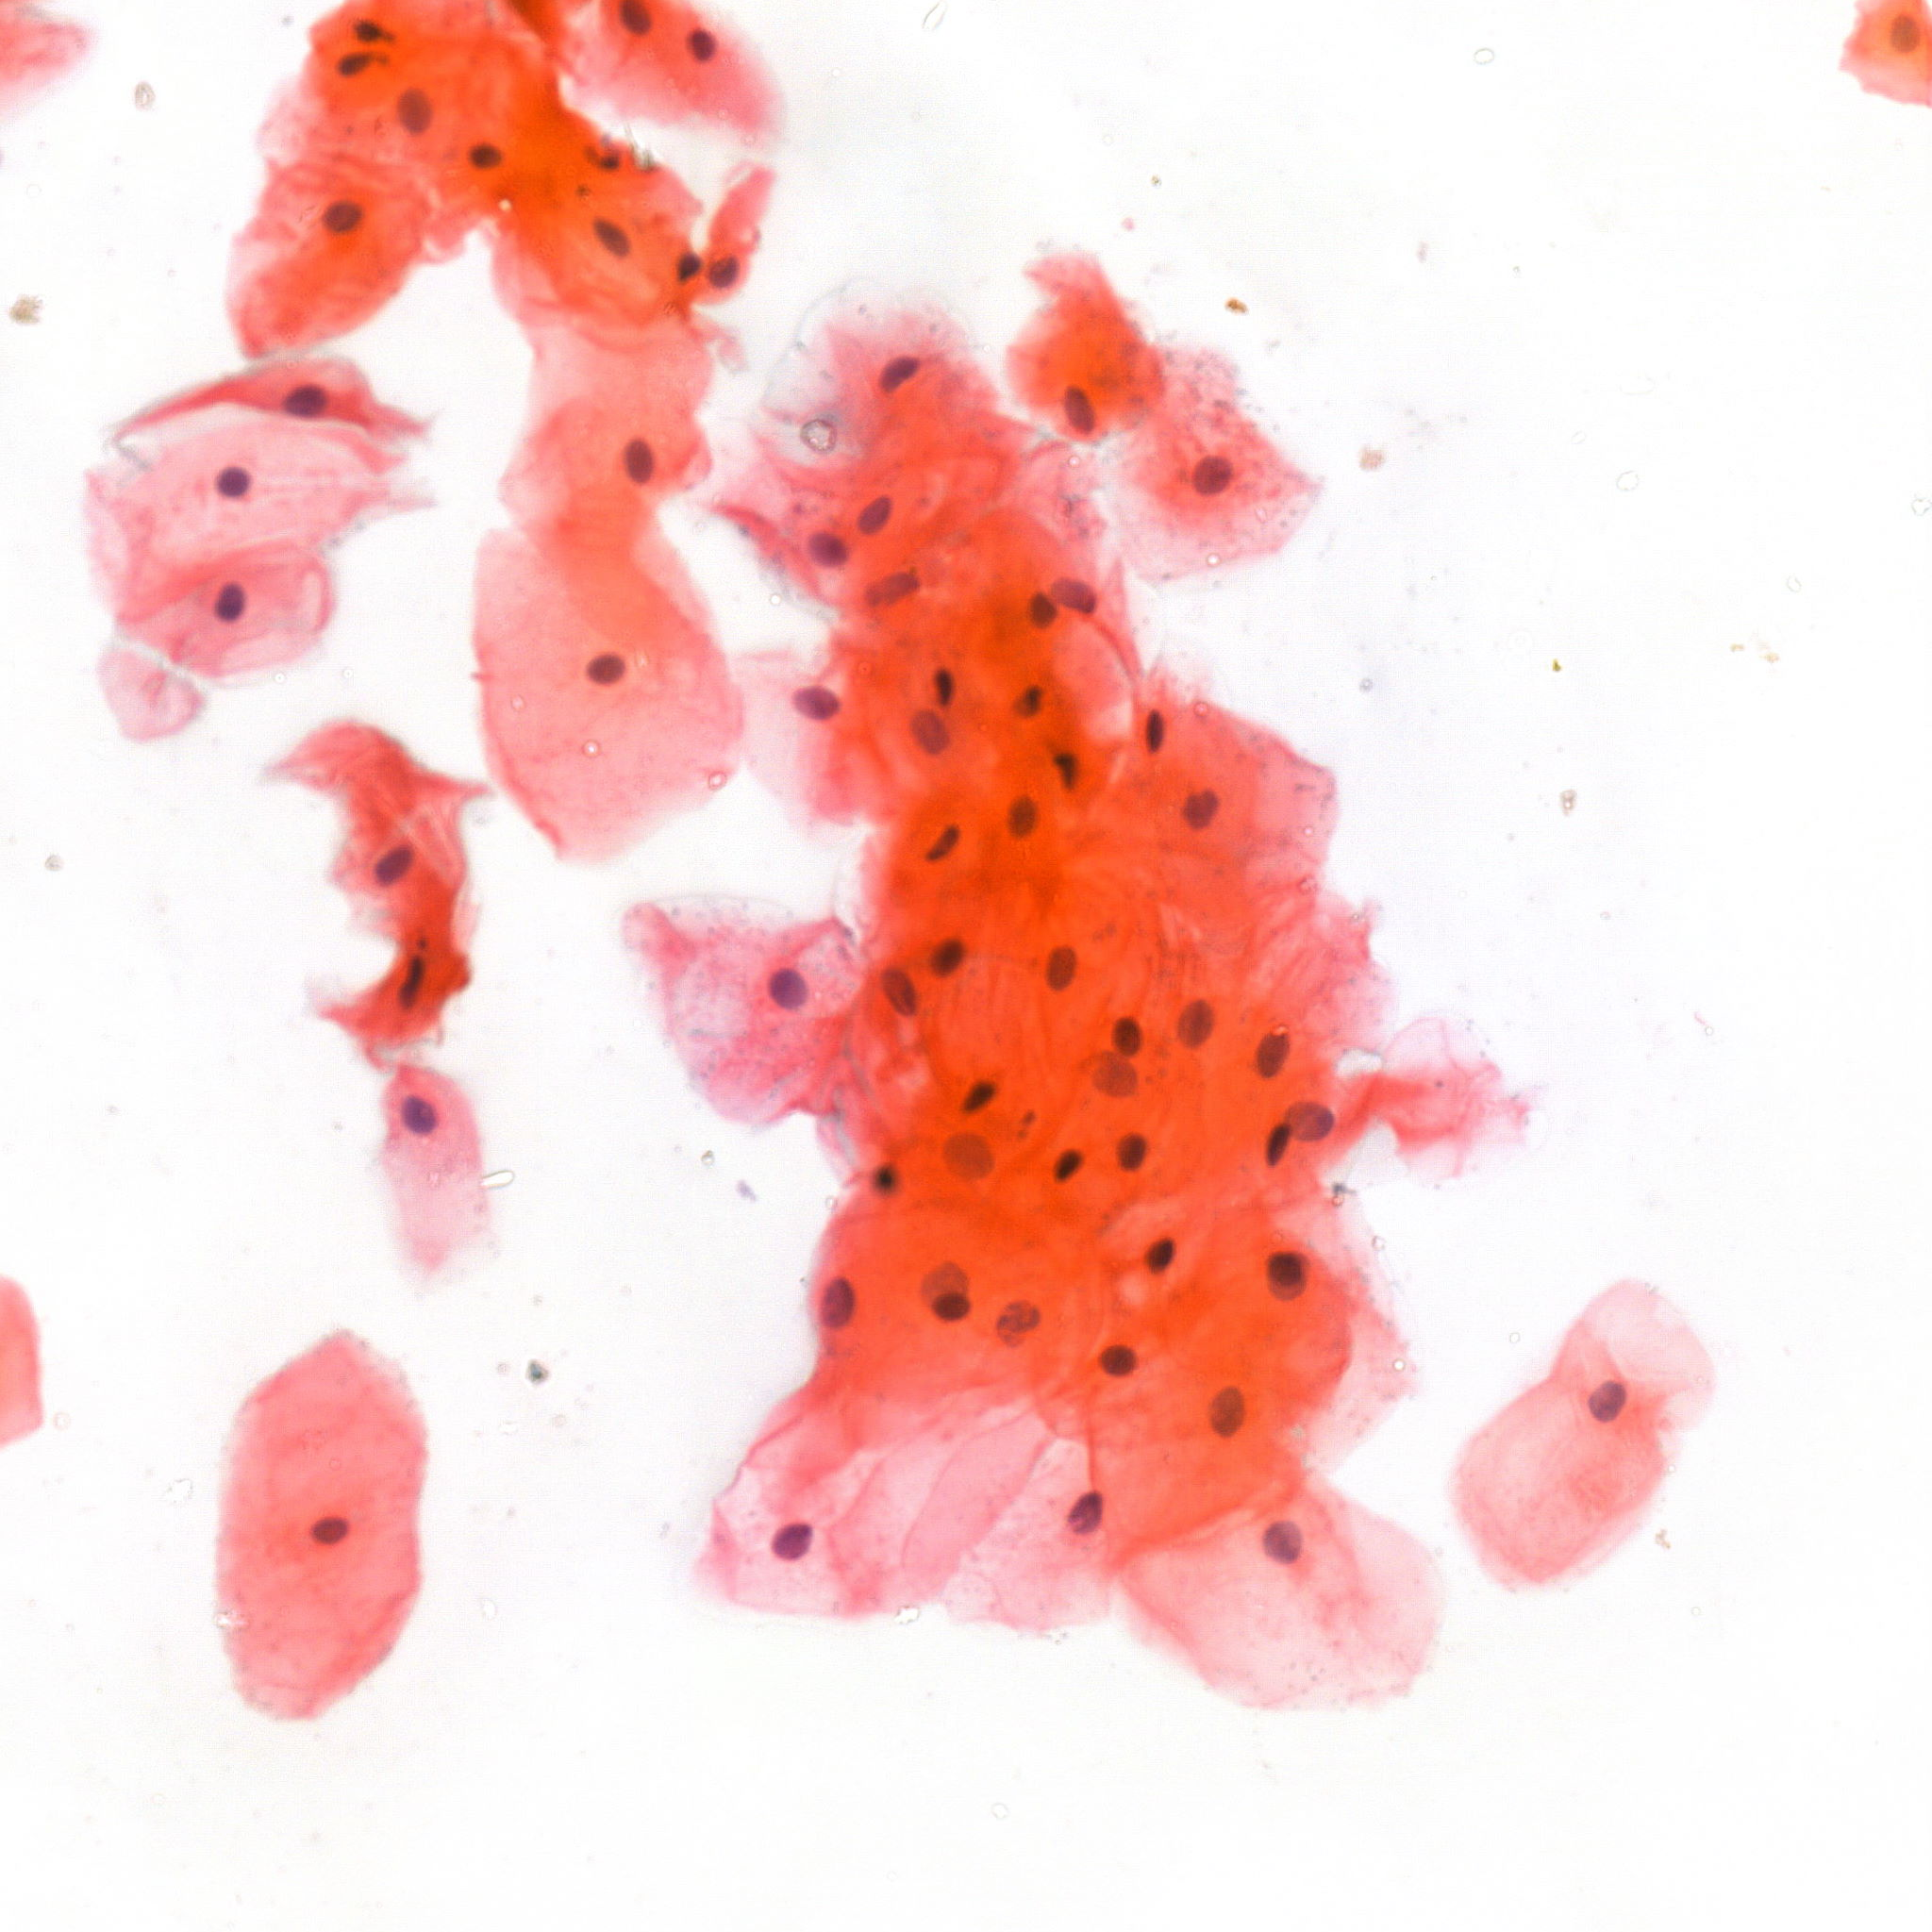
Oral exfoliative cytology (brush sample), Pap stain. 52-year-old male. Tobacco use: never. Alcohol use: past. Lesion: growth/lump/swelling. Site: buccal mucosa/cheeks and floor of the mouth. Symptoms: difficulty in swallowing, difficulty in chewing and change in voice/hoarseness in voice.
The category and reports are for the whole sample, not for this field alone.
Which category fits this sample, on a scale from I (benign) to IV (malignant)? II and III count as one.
Category I: benign squamous cells without atypia.
Patient's initial cytology report: Normal.
Review of this slide: Normal.
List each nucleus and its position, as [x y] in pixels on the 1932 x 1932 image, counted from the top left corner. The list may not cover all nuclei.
Nuclei: [636 18]; [703 47]; [414 113]; [485 156]; [343 217]; [612 238]; [724 273]; [899 375]; [305 400]; [1078 410]; [639 462]; [1212 475]; [232 482]; [876 515]; [830 550]; [894 589]; [1074 596]; [231 603]; [1042 611]; [605 670]; [816 703]; [1156 732]; [930 733]; [1201 812]; [1022 817]; [943 843]; [395 866]; [946 957]; [1062 967]; [788 989]; [899 992]; [1195 1025]; [1127 1037]; [1273 1055]; [1115 1074]; [980 1095]; [419 1117]; [1311 1122]; [1277 1146]; [1131 1154]; [968 1157]; [1069 1166]; [1159 1256]; [1287 1275]; [943 1284]; [837 1303]; [1019 1326]; [1119 1363]; [1607 1402]; [1228 1413]; [1087 1513]; [331 1530]; [791 1543]; [1282 1544]